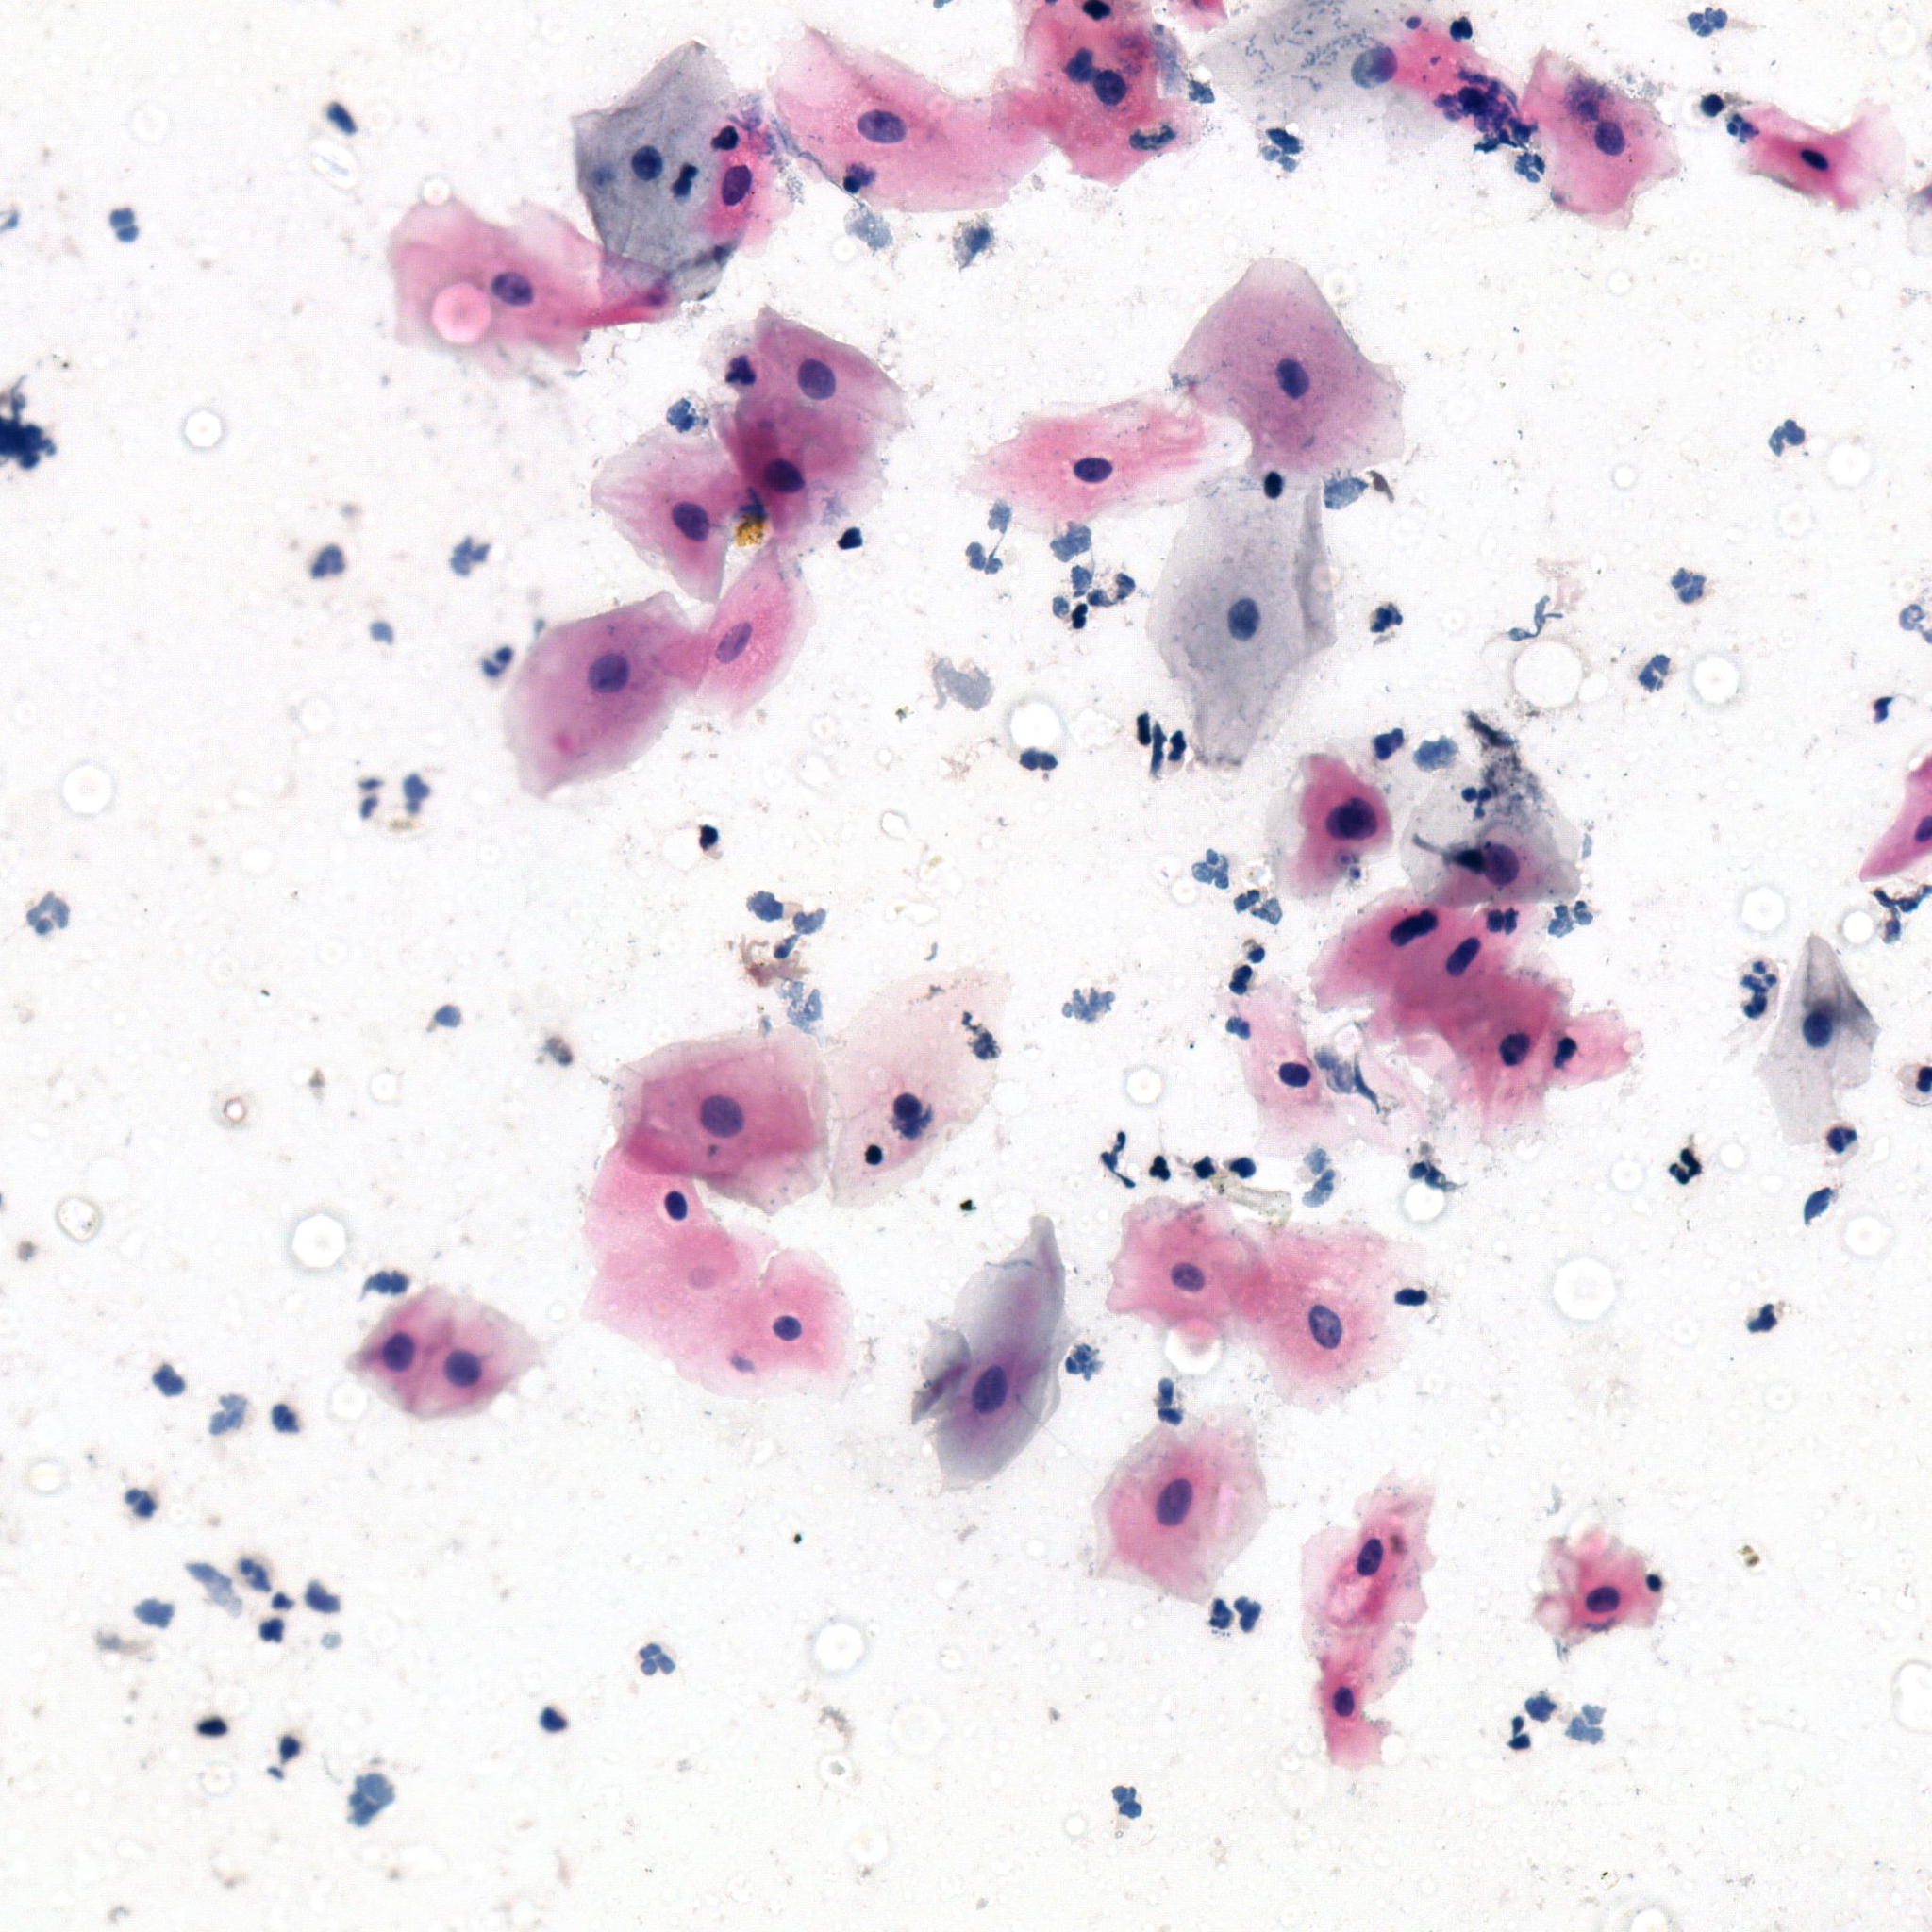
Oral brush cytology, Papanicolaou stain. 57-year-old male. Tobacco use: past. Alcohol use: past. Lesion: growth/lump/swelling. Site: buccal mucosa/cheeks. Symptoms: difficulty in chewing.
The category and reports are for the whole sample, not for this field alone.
Sample category II or III (scale I to IV): mild changes up to atypical or suspicious cells, not definitely malignant.
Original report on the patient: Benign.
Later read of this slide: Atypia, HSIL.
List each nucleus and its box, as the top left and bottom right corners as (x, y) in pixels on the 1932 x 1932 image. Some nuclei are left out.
Nuclei: (1083, 0), (1110, 21); (1065, 48), (1093, 84); (1351, 47), (1395, 89); (1092, 69), (1126, 106); (1460, 90), (1487, 114); (858, 108), (906, 142); (1594, 120), (1626, 155); (1800, 148), (1828, 170); (631, 145), (662, 180); (721, 165), (752, 205); (490, 272), (533, 304); (1275, 358), (1309, 397); (798, 359), (835, 398); (1073, 458), (1112, 482); (766, 460), (804, 492); (671, 502), (709, 541); (1227, 597), (1260, 641); (715, 622), (752, 663); (586, 653), (629, 692); (1325, 796), (1375, 839); (1915, 814), (1931, 841); (1481, 841), (1519, 885); (1388, 908), (1437, 946); (1444, 937), (1480, 976); (1804, 1015), (1832, 1045); (1498, 1031), (1530, 1066); (1279, 1064), (1310, 1086); (892, 1092), (923, 1124); (699, 1094), (744, 1137); (663, 1191), (687, 1220); (1171, 1262), (1205, 1291); (1307, 1304), (1342, 1348); (773, 1315), (802, 1340); (380, 1331), (415, 1370); (443, 1349), (480, 1386); (972, 1365), (1007, 1413); (1154, 1478), (1192, 1525); (1358, 1540), (1382, 1574); (1586, 1587), (1619, 1612); (1333, 1689), (1354, 1716)